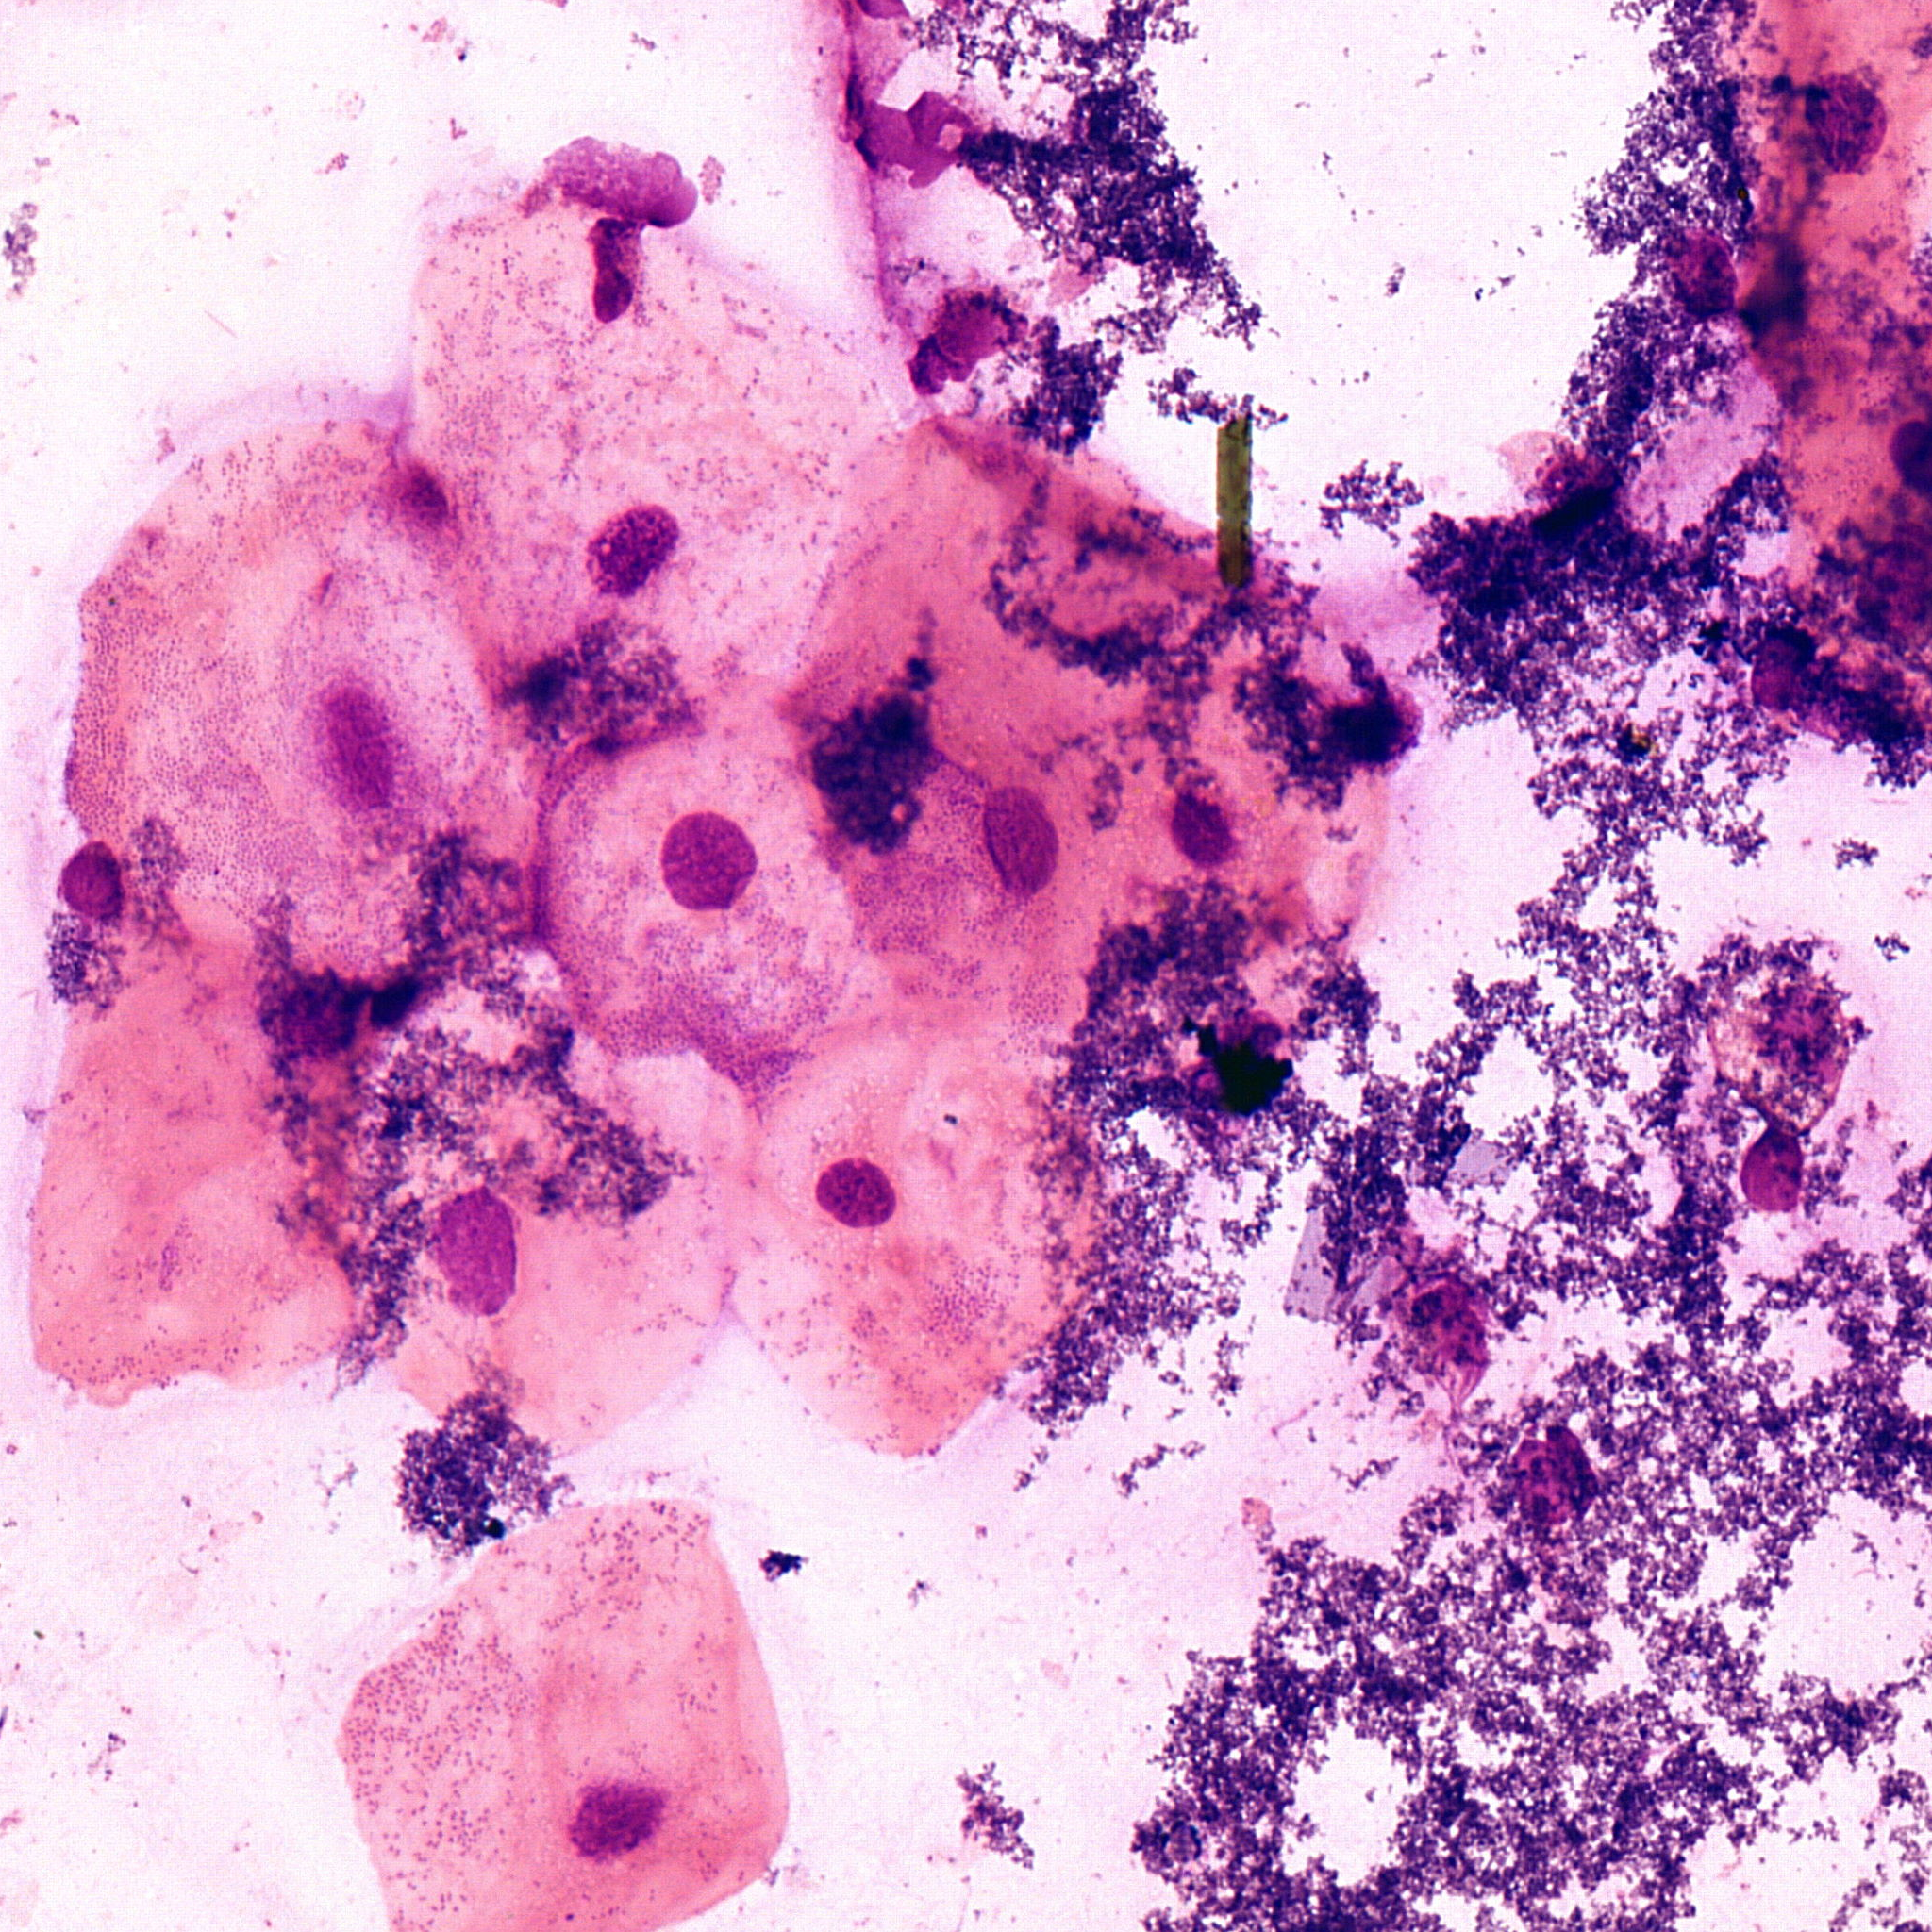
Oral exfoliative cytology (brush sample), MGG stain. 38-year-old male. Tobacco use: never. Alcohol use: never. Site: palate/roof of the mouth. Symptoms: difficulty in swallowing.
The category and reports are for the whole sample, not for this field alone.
Cytological category of the sample: I of IV, benign squamous cells without atypia.
Original report on the patient: Normal.
Later read of this slide: NILM.
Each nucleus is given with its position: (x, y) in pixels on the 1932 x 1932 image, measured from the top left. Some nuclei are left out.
Nuclei: (1847, 123); (632, 550); (358, 749); (1203, 828); (1020, 843); (708, 860); (856, 1192); (477, 1249); (618, 1822)